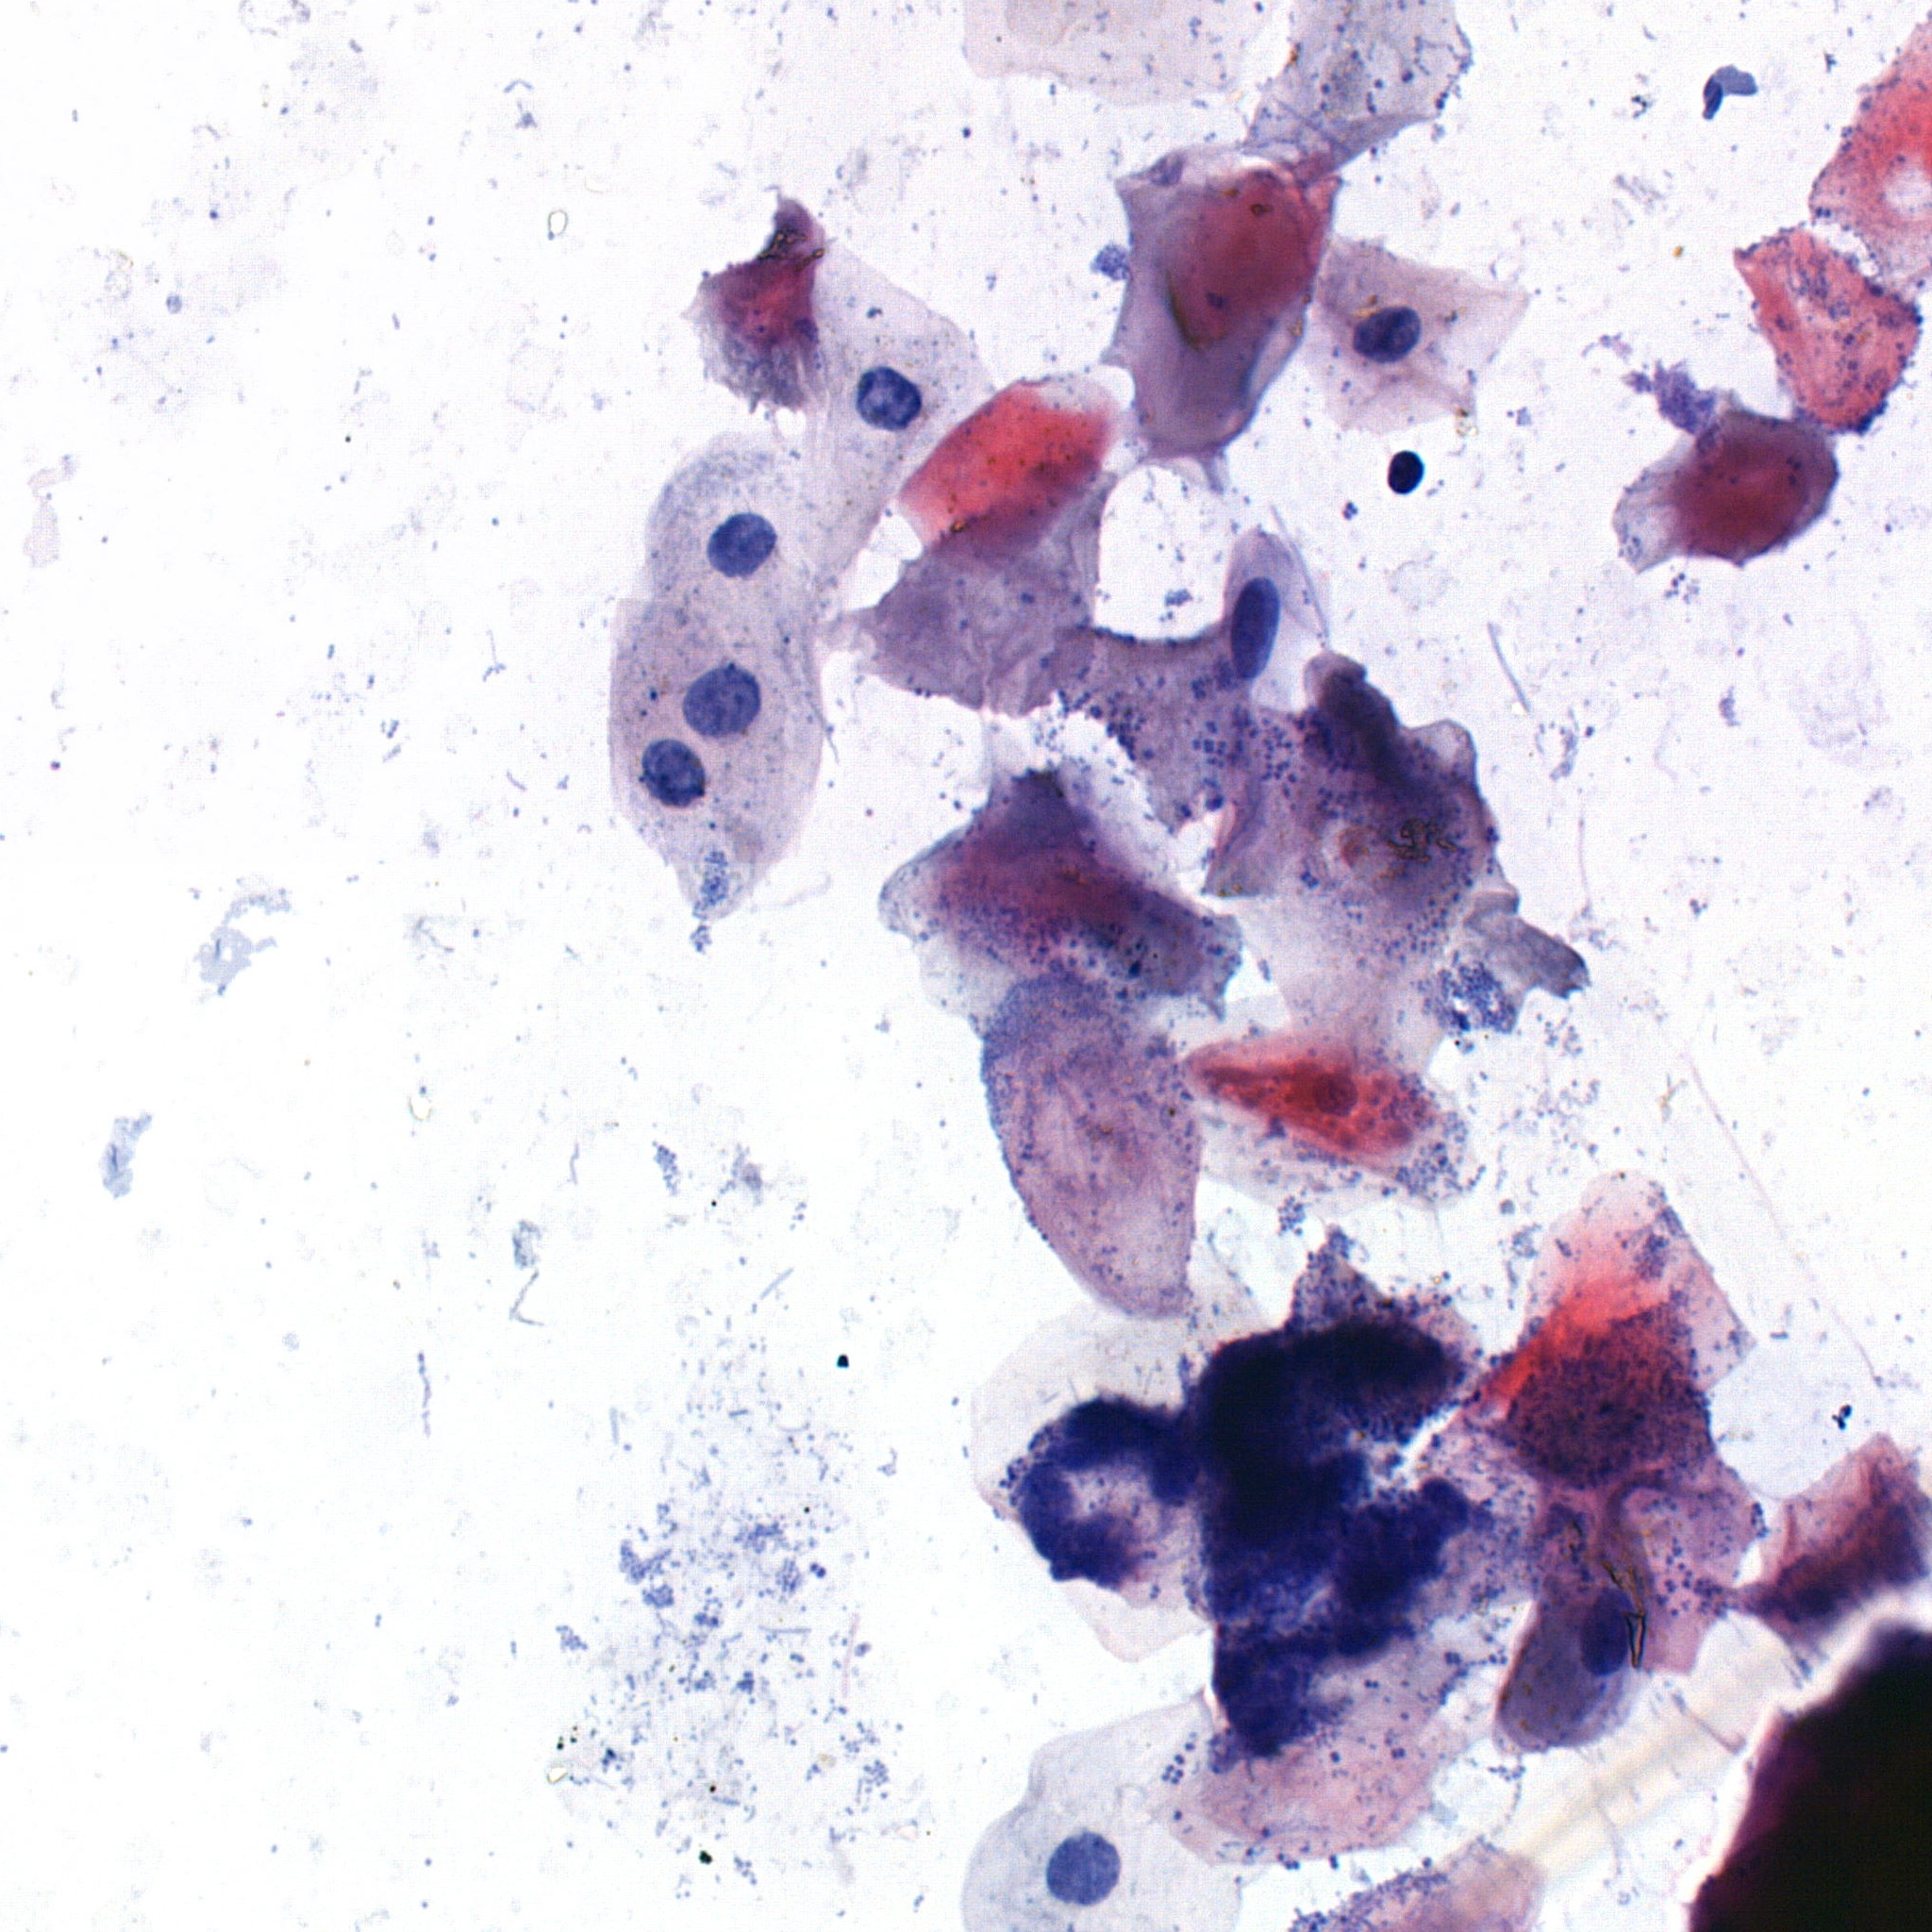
Cells brushed from the oral mucosa, Papanicolaou stain.
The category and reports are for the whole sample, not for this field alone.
The sample was graded category I on a scale from I to IV: normal or benign squamous epithelial cells, no cytological atypia.
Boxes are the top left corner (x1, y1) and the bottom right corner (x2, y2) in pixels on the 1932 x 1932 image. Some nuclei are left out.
Nuclei: x1=1354, y1=306, x2=1420, y2=363; x1=858, y1=368, x2=920, y2=427; x1=708, y1=513, x2=774, y2=575; x1=1230, y1=578, x2=1278, y2=677; x1=683, y1=670, x2=760, y2=737; x1=642, y1=739, x2=705, y2=805; x1=1313, y1=1074, x2=1358, y2=1115; x1=1581, y1=1591, x2=1632, y2=1673; x1=1045, y1=1834, x2=1120, y2=1905
Original report on the patient: Normal.
Later read of this slide: NILM.